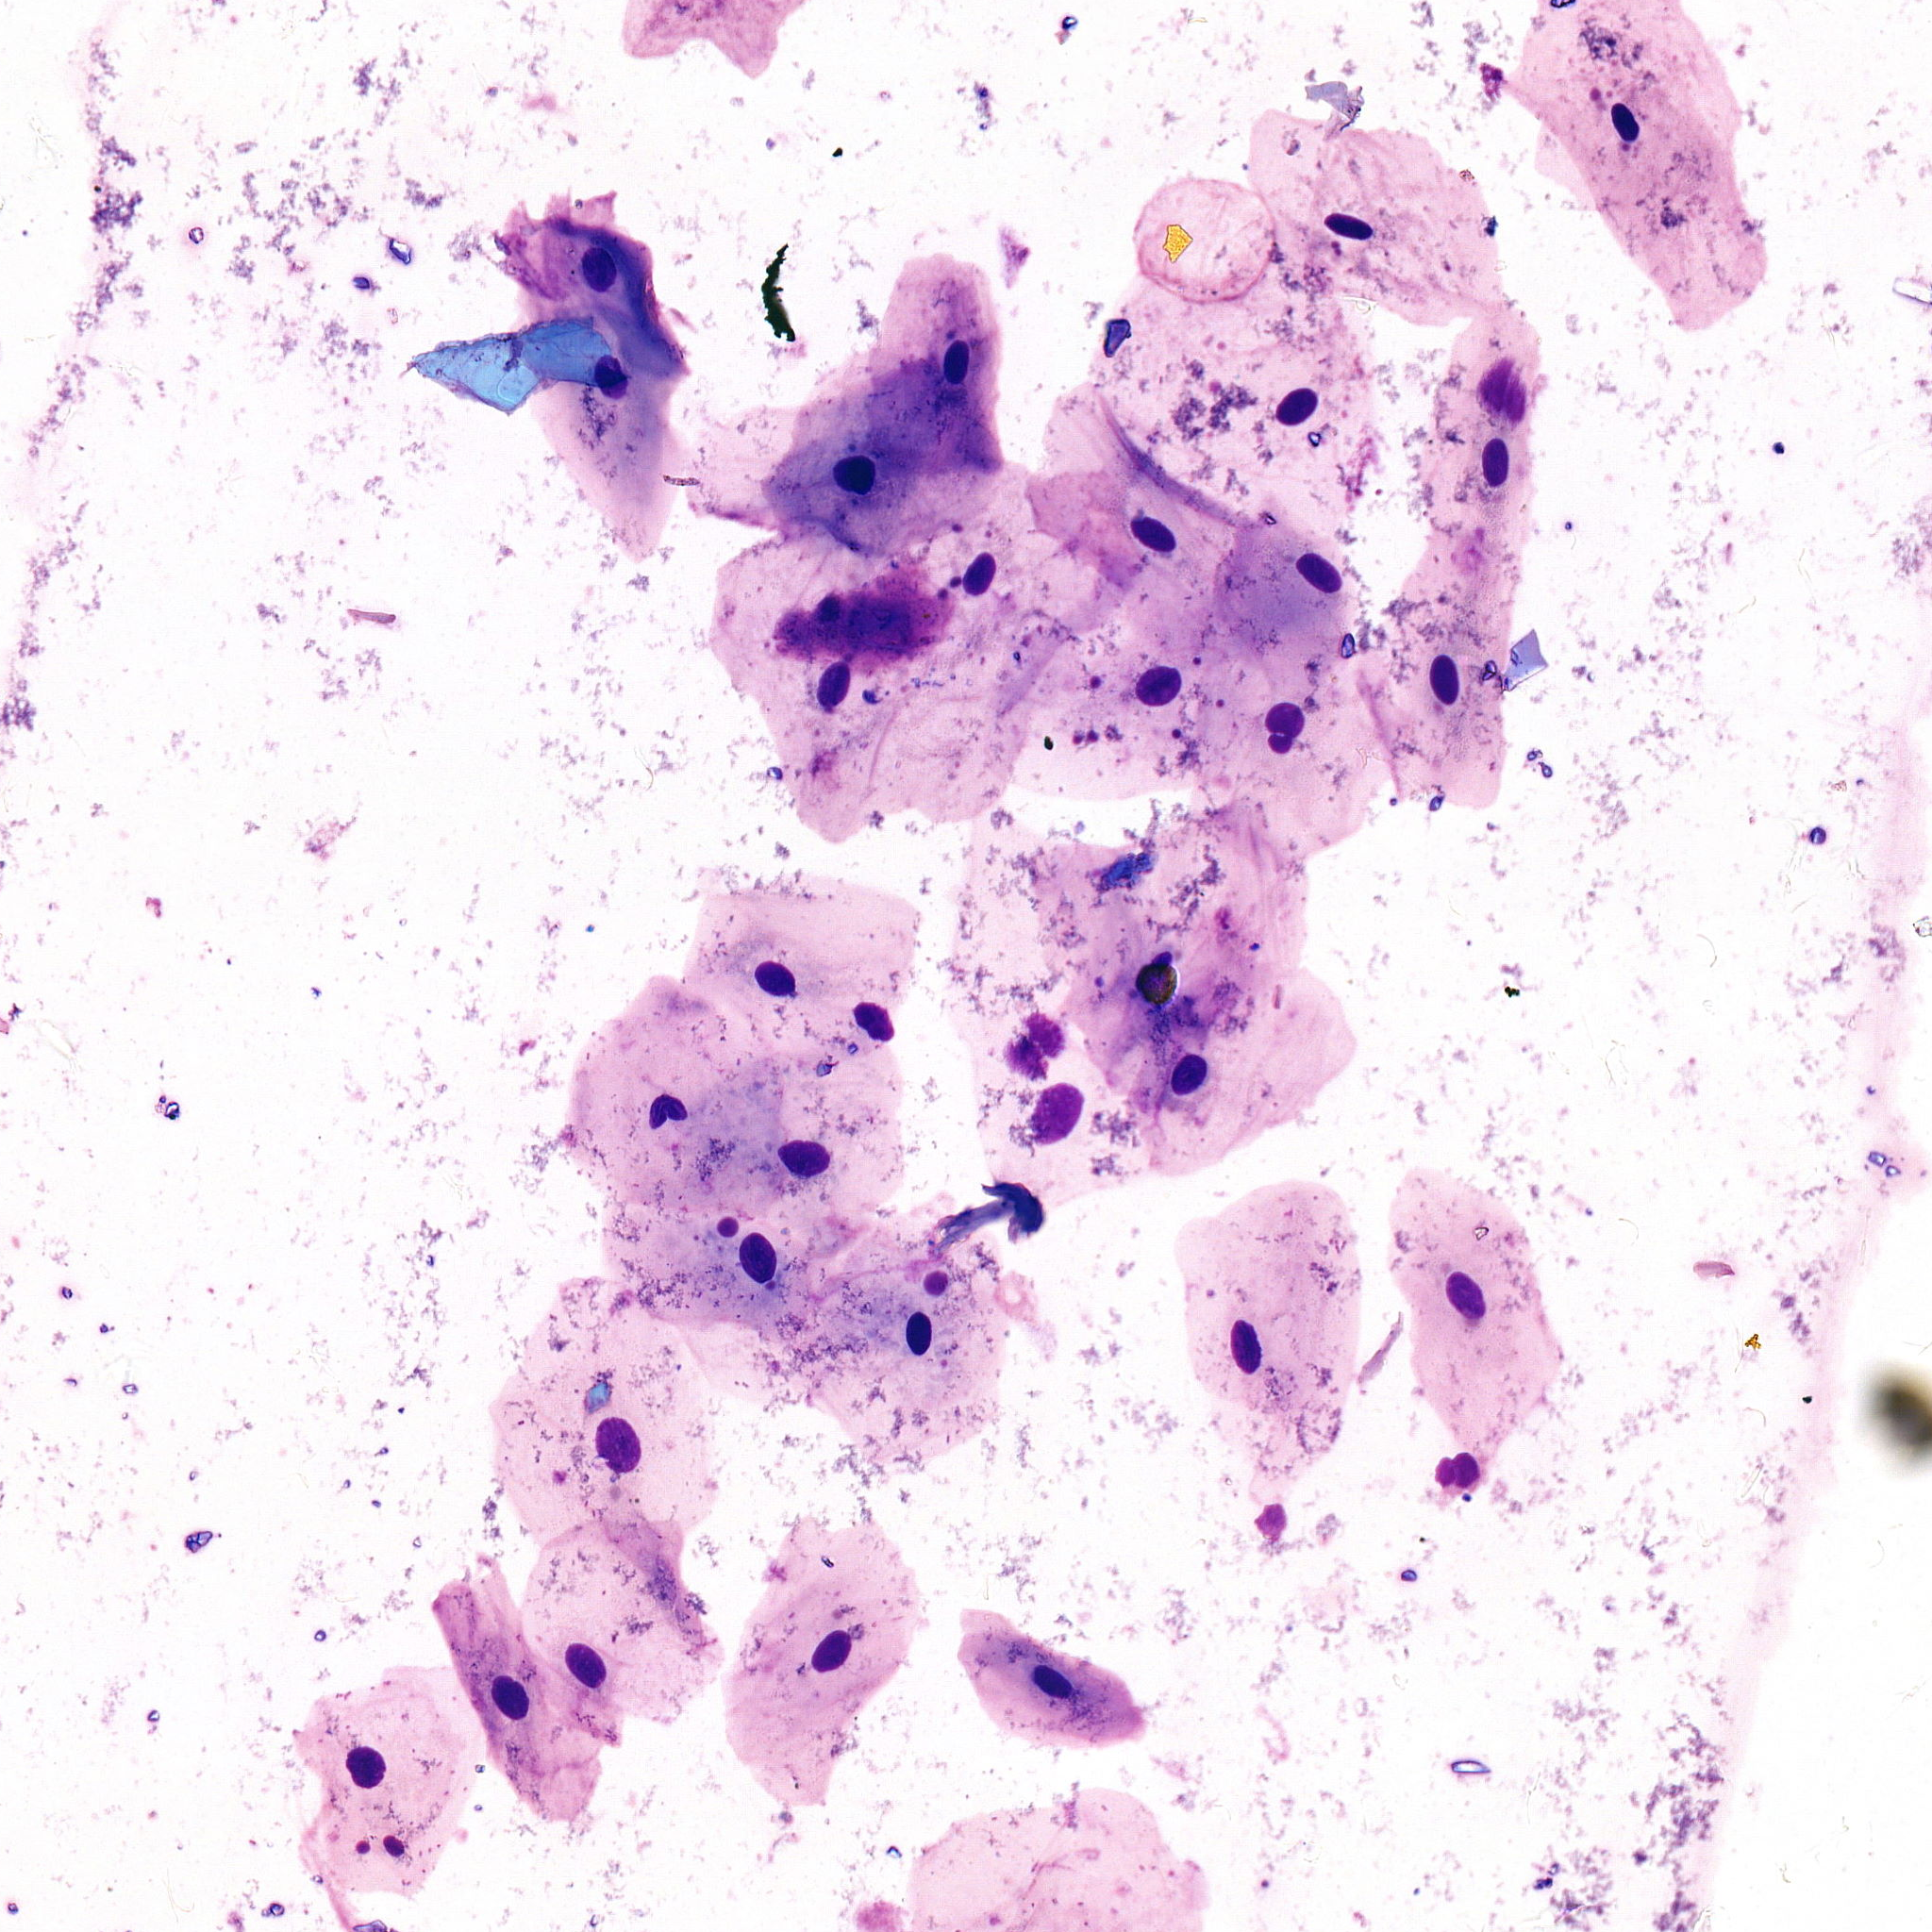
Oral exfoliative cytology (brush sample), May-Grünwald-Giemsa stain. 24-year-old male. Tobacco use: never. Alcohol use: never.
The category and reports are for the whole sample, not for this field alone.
Cytological category of the sample: I of IV, benign squamous cells without atypia.
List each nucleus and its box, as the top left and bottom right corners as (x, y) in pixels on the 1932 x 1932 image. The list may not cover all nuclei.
Nuclei: (1612, 101), (1638, 143); (1326, 212), (1372, 241); (582, 246), (618, 292); (942, 341), (968, 384); (594, 353), (627, 399); (1274, 388), (1318, 426); (1482, 439), (1508, 489); (834, 458), (875, 495); (1129, 516), (1177, 552); (1295, 552), (1341, 593); (963, 553), (995, 595); (817, 595), (843, 625); (1430, 655), (1459, 706); (817, 661), (850, 709); (1137, 667), (1183, 708); (1266, 702), (1305, 738); (755, 960), (797, 995); (855, 1002), (894, 1041); (1172, 1054), (1207, 1096); (649, 1093), (689, 1130); (1030, 1082), (1083, 1145); (778, 1140), (830, 1176); (740, 1232), (778, 1283); (1447, 1271), (1486, 1320); (905, 1312), (932, 1357); (1230, 1320), (1260, 1374); (594, 1418), (641, 1474); (812, 1631), (852, 1674); (564, 1641), (606, 1689); (1034, 1666), (1073, 1697); (491, 1675), (529, 1722); (345, 1746), (386, 1790)
Original report on the patient: Normal.
Later read of this slide: Normal.